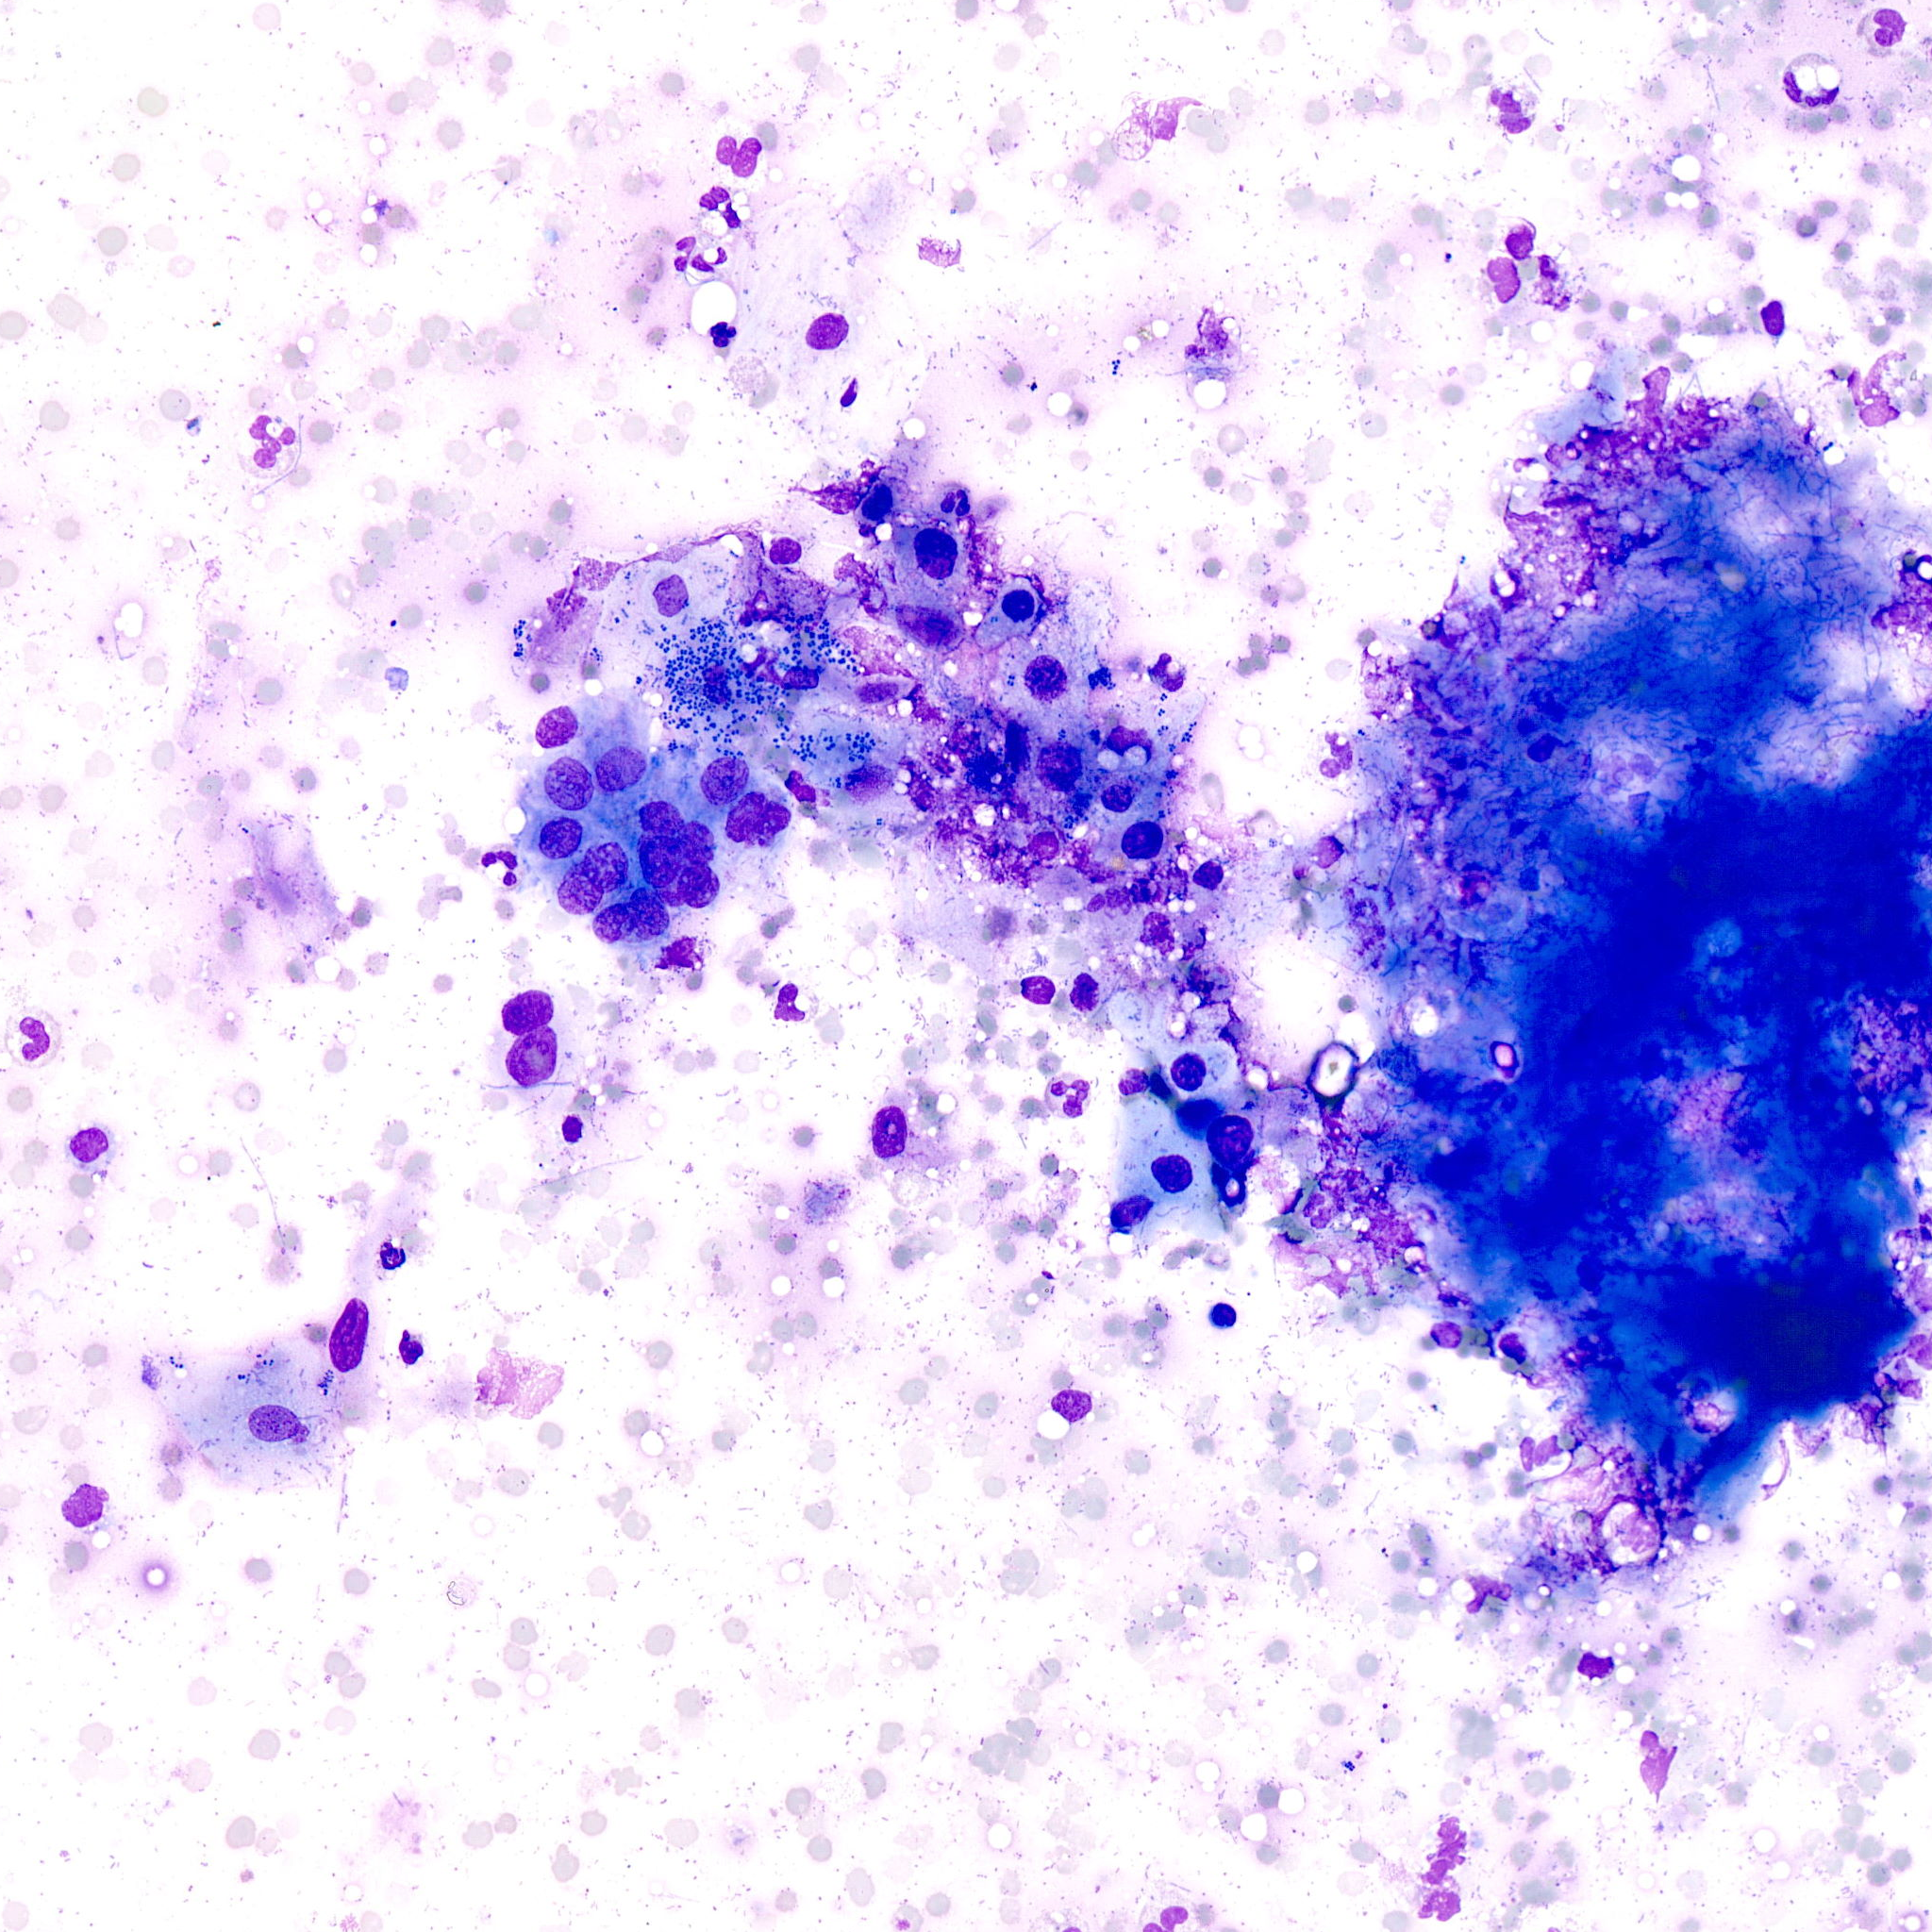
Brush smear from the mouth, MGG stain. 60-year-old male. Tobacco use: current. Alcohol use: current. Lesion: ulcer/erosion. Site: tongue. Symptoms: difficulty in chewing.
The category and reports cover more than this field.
Sample category II or III (scale I to IV): mild changes up to atypical or suspicious cells, not definitely malignant.
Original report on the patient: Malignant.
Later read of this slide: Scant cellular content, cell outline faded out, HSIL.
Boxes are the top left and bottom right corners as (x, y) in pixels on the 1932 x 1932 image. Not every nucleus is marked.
Nuclei: (860, 483), (893, 524); (912, 526), (958, 580); (652, 575), (689, 617); (1001, 588), (1037, 623); (892, 604), (957, 645); (1023, 655), (1067, 702); (703, 666), (729, 695); (1035, 743), (1082, 790); (594, 746), (646, 791); (702, 758), (749, 805); (544, 757), (592, 809); (1100, 781), (1135, 812); (726, 792), (791, 840); (639, 803), (682, 833); (538, 817), (582, 858); (1121, 820), (1164, 859); (680, 824), (713, 860); (641, 838), (682, 889); (582, 841), (627, 891); (1191, 859), (1224, 891); (677, 866), (718, 909); (558, 865), (601, 914); (630, 889), (669, 939); (593, 903), (631, 941); (1176, 1099), (1219, 1138); (1151, 1154), (1192, 1193)